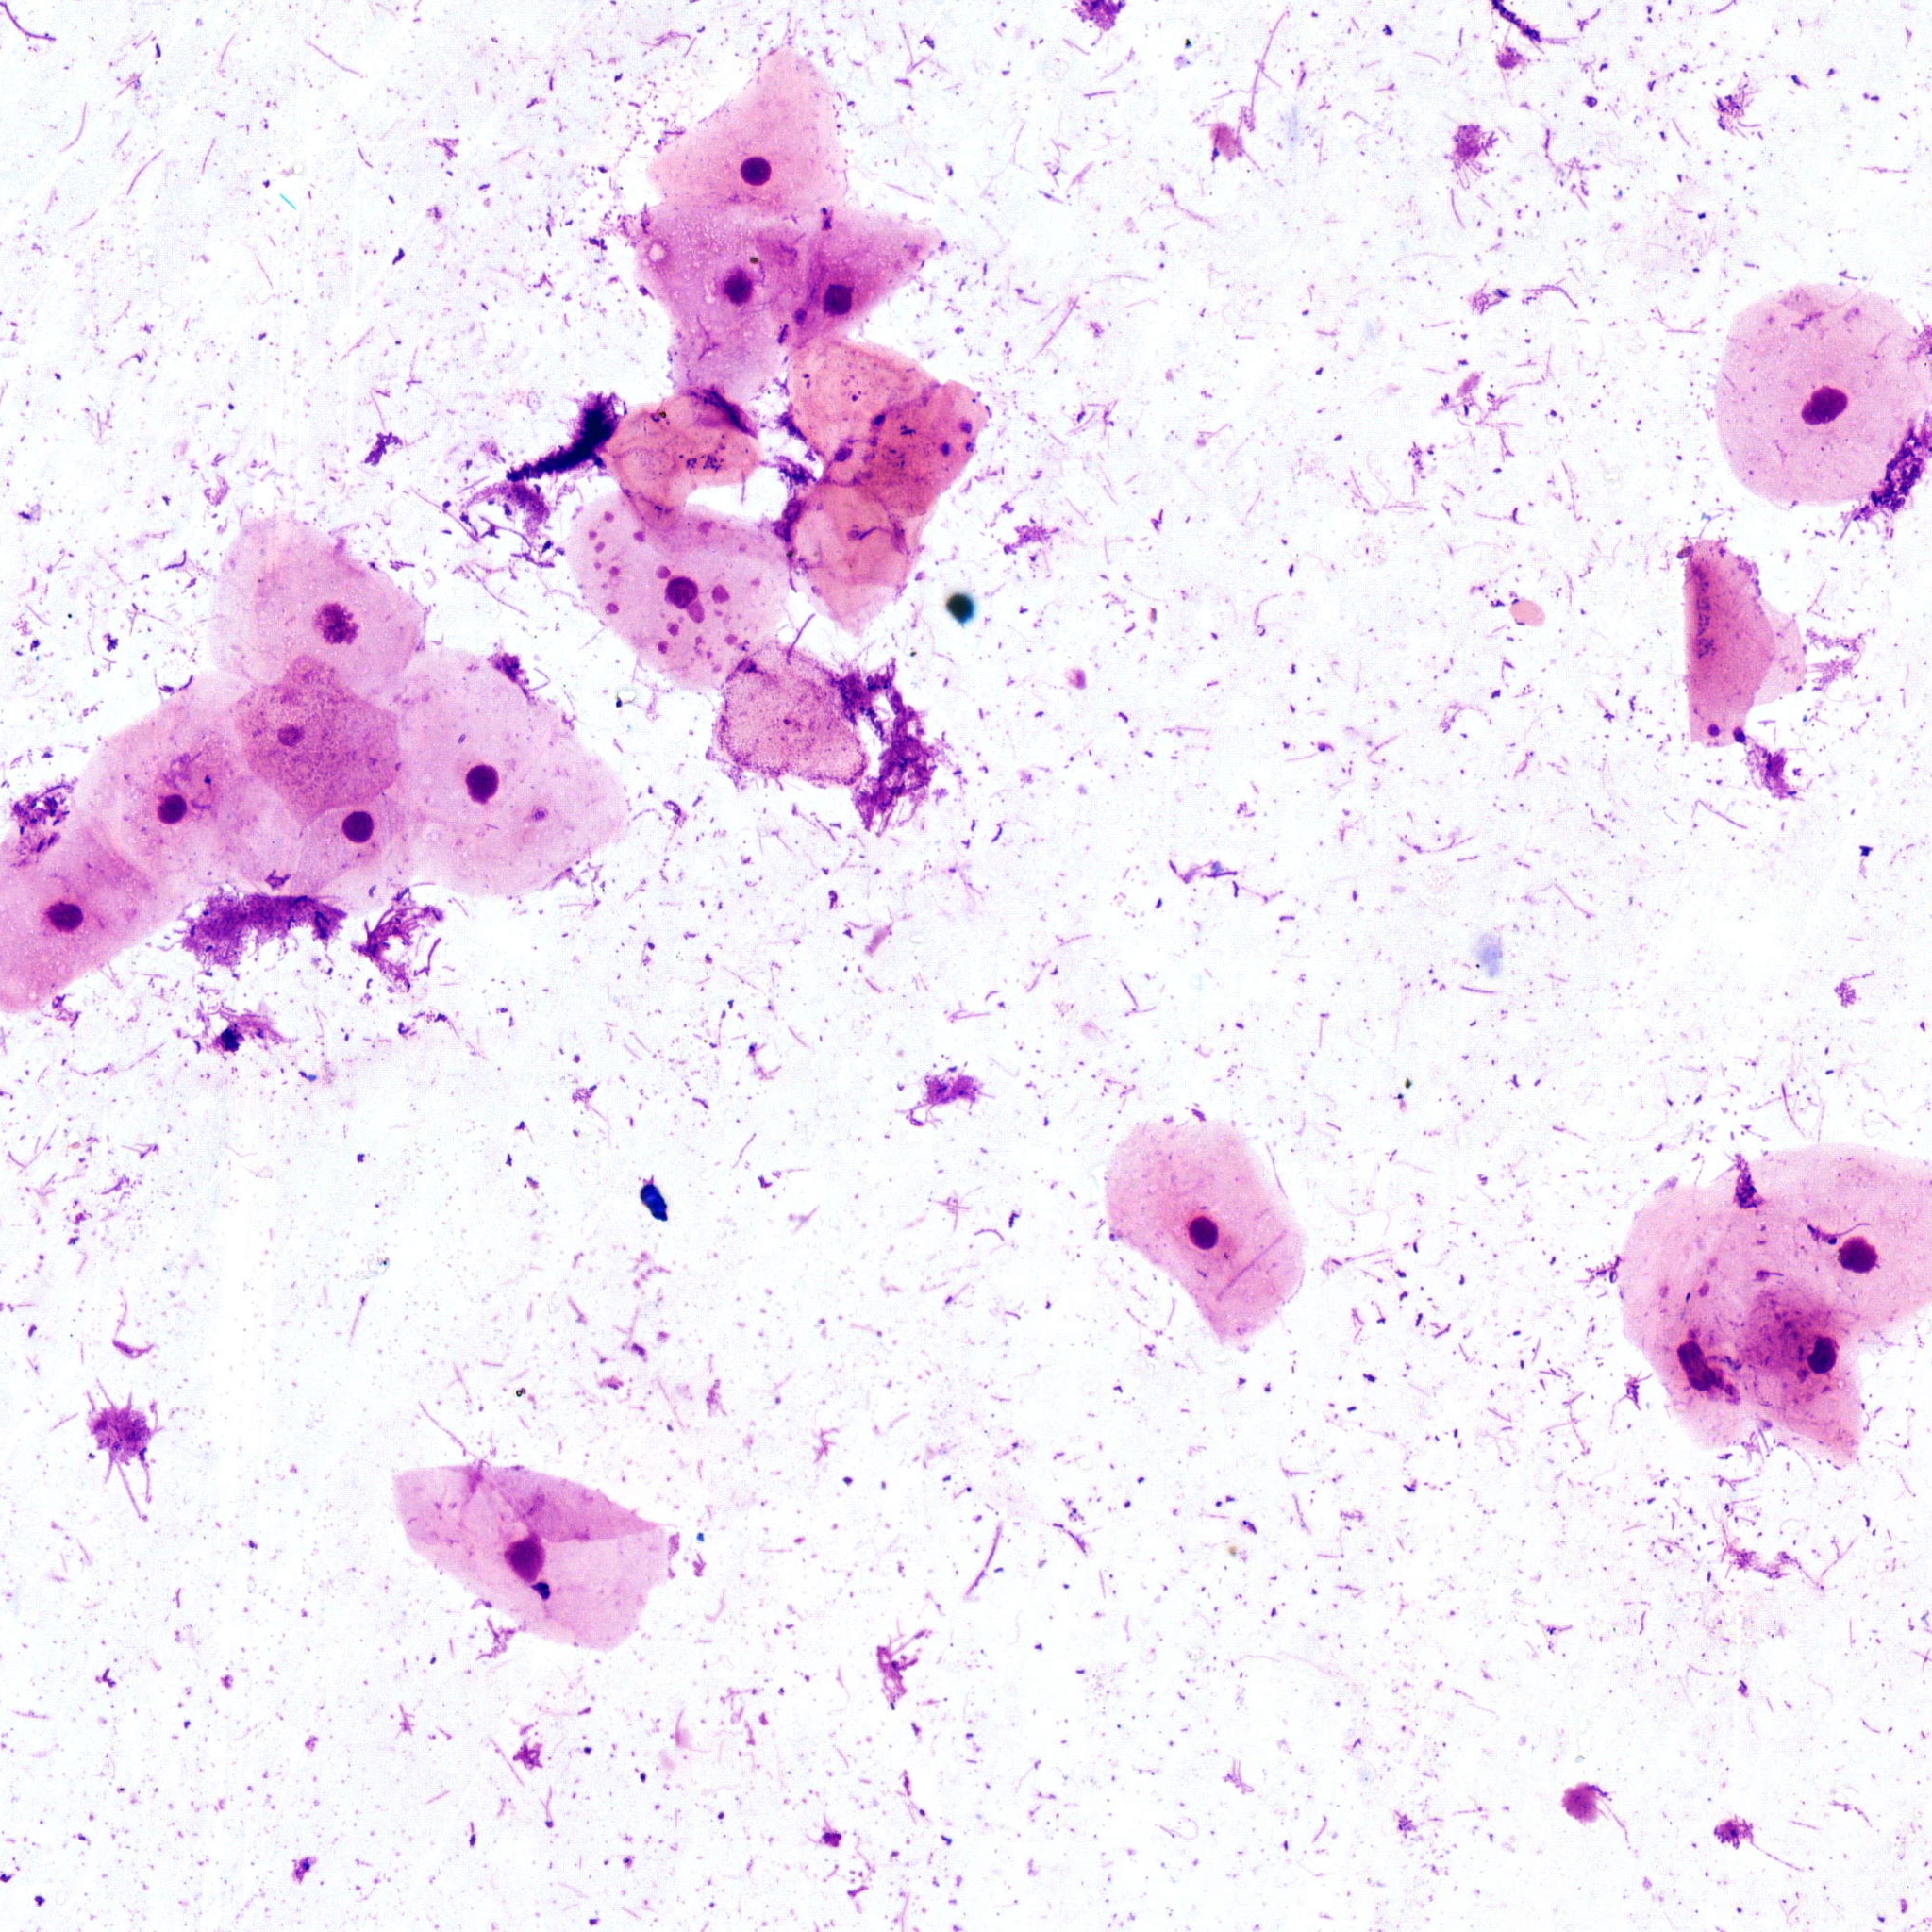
Oral exfoliative cytology (brush sample), May-Grünwald-Giemsa stain.
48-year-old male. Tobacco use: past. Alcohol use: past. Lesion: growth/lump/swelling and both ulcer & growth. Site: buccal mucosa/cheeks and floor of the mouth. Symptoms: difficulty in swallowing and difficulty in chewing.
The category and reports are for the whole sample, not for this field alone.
Cytological category of the sample: I of IV, normal or benign squamous epithelial cells, no cytological atypia.
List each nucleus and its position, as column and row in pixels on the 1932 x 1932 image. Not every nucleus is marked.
Nuclei: column 755, row 171; column 738, row 286; column 839, row 300; column 1824, row 404; column 681, row 592; column 335, row 625; column 292, row 735; column 482, row 783; column 172, row 809; column 357, row 827; column 65, row 916; column 1203, row 1232; column 1858, row 1254; column 1822, row 1354; column 1696, row 1365; column 525, row 1558
Original report on the patient: Normal.
Later read of this slide: Normal, poor quality.